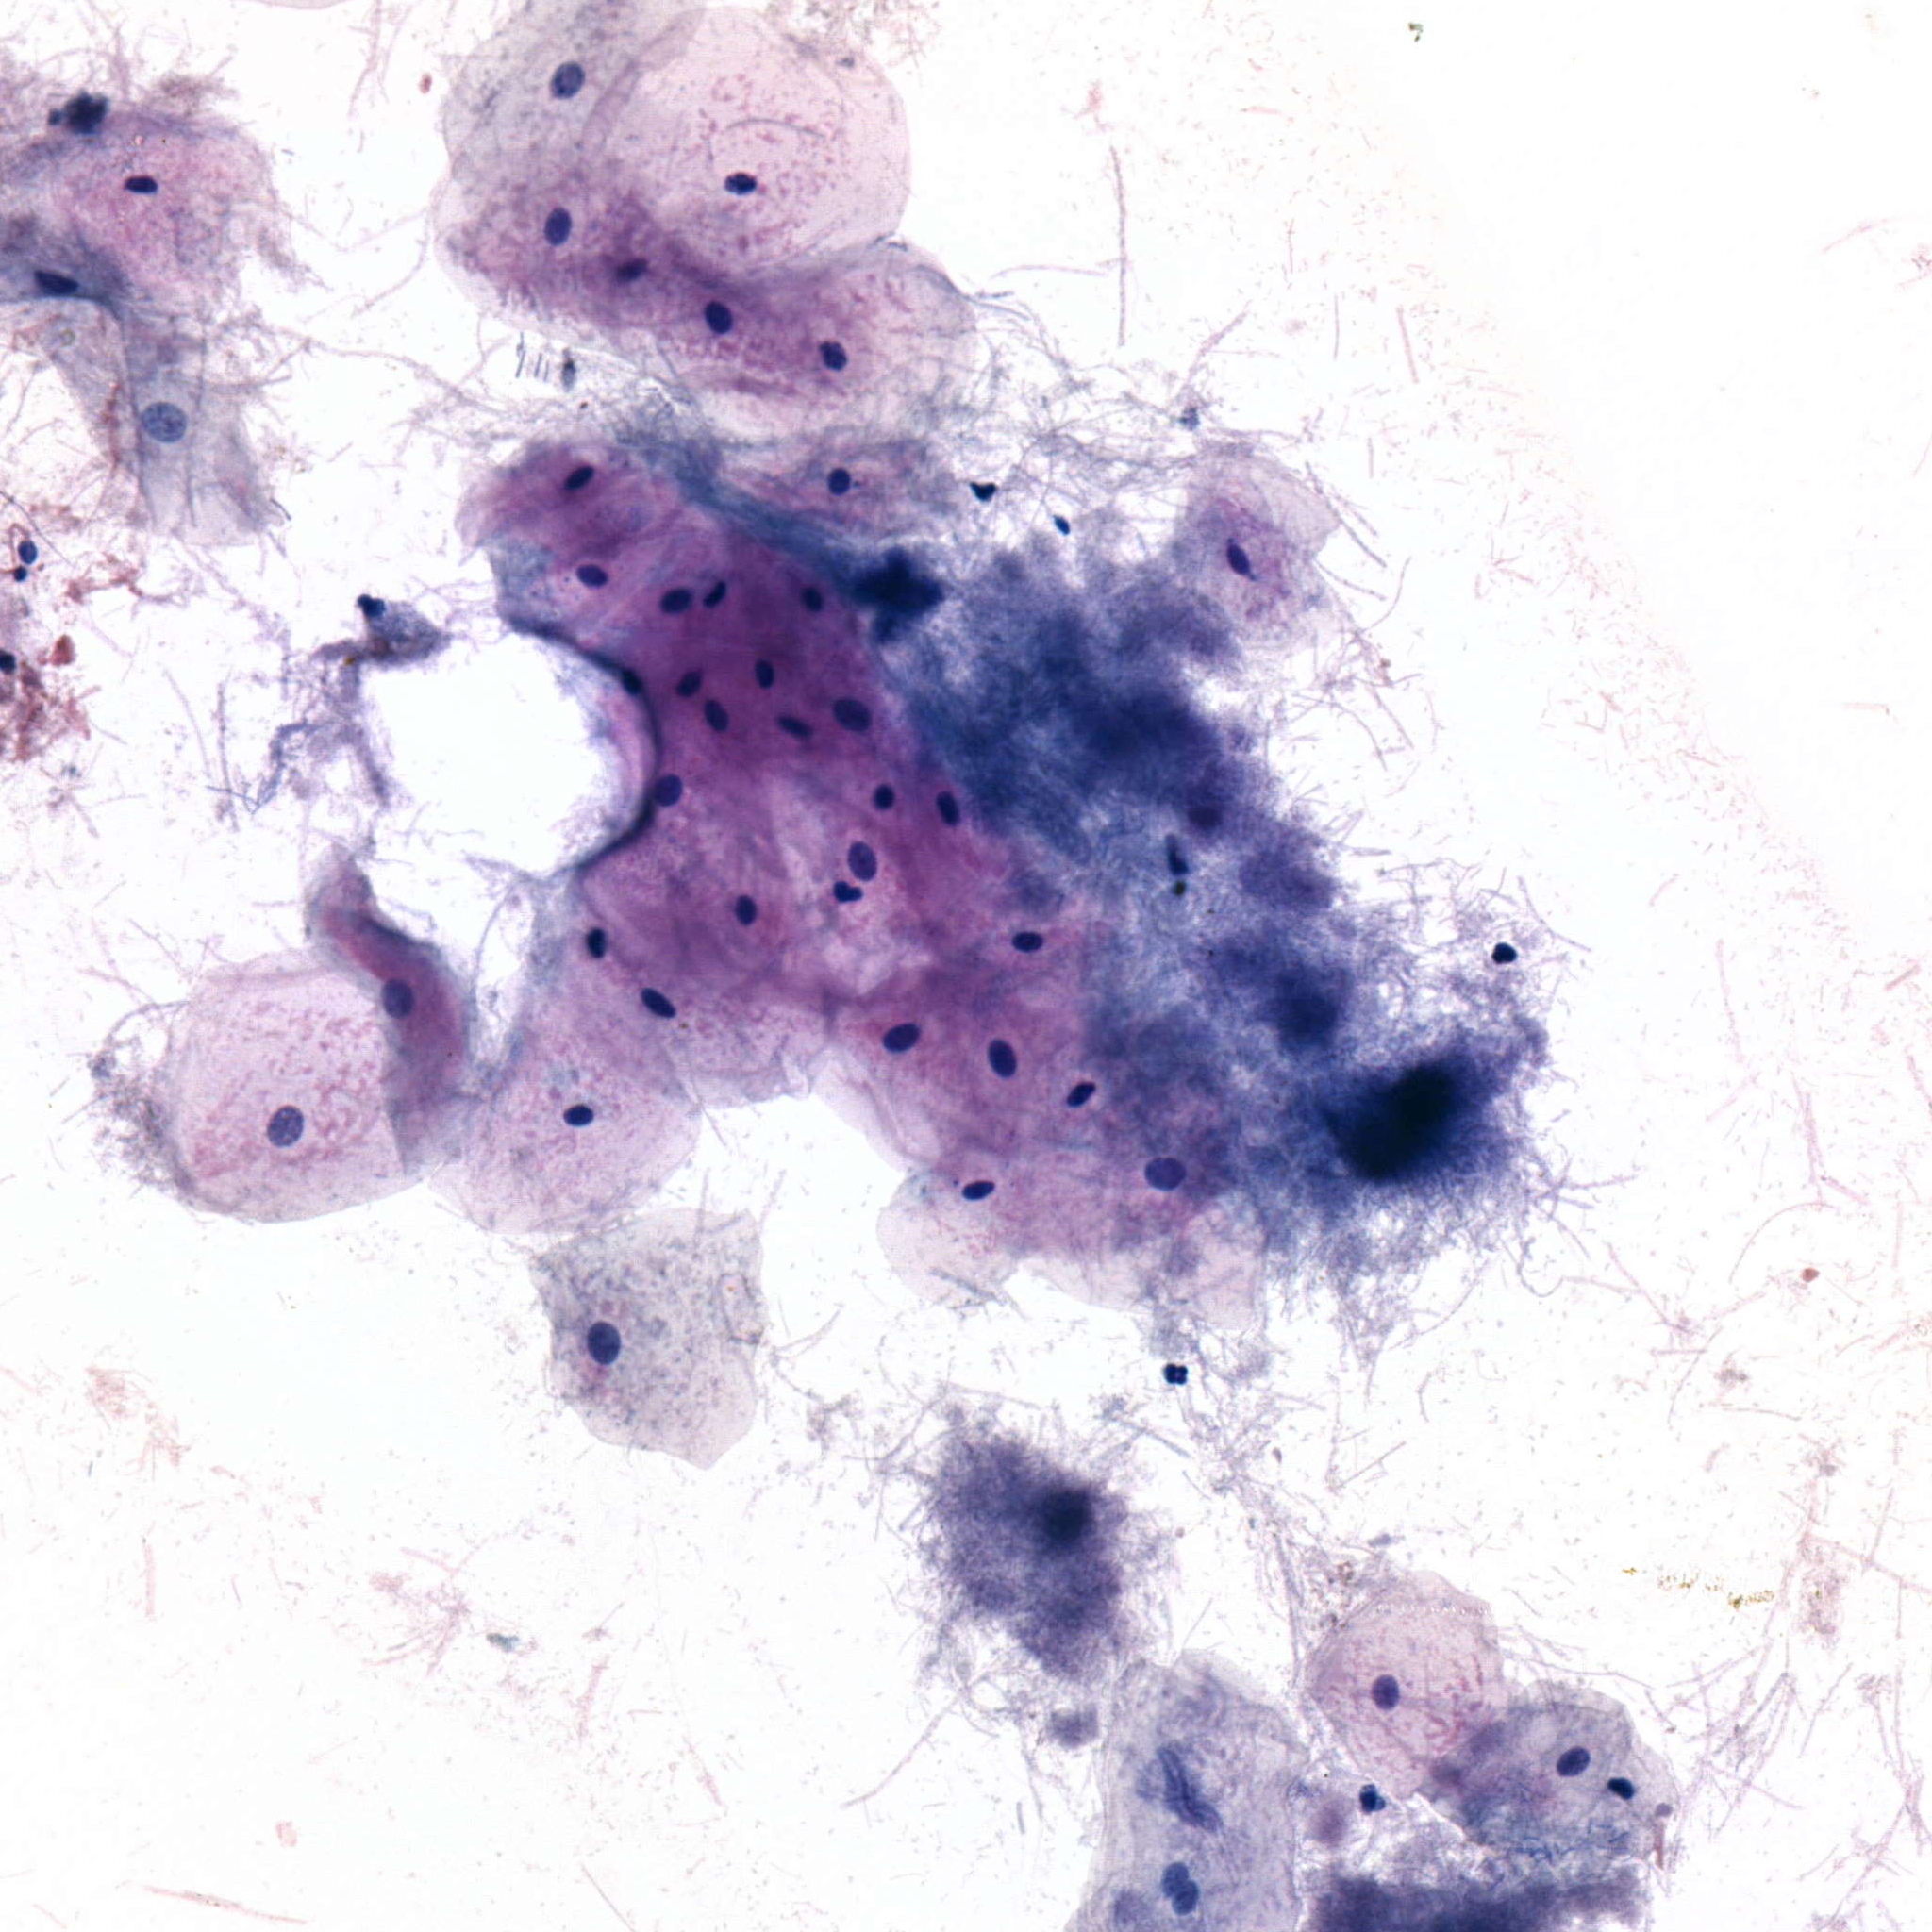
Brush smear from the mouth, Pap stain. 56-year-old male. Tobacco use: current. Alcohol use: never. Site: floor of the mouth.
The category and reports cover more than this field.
Cytological category of the sample: II or III of IV, mild changes up to atypical or suspicious cells, not definitely malignant.
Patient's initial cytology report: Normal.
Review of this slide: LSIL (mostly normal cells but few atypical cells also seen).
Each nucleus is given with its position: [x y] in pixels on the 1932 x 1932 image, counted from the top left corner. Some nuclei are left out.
Nuclei: [567 80]; [739 184]; [141 184]; [558 226]; [631 271]; [718 317]; [834 355]; [165 422]; [579 477]; [839 481]; [1239 560]; [591 575]; [812 600]; [676 600]; [764 674]; [688 684]; [851 714]; [716 716]; [666 790]; [883 797]; [948 808]; [862 862]; [745 910]; [1027 941]; [596 943]; [398 999]; [658 1003]; [901 1037]; [1002 1058]; [1082 1095]; [578 1115]; [285 1126]; [1165 1174]; [979 1191]; [603 1343]; [1385 1692]; [1574 1761]; [1374 1798]; [1180 1889]